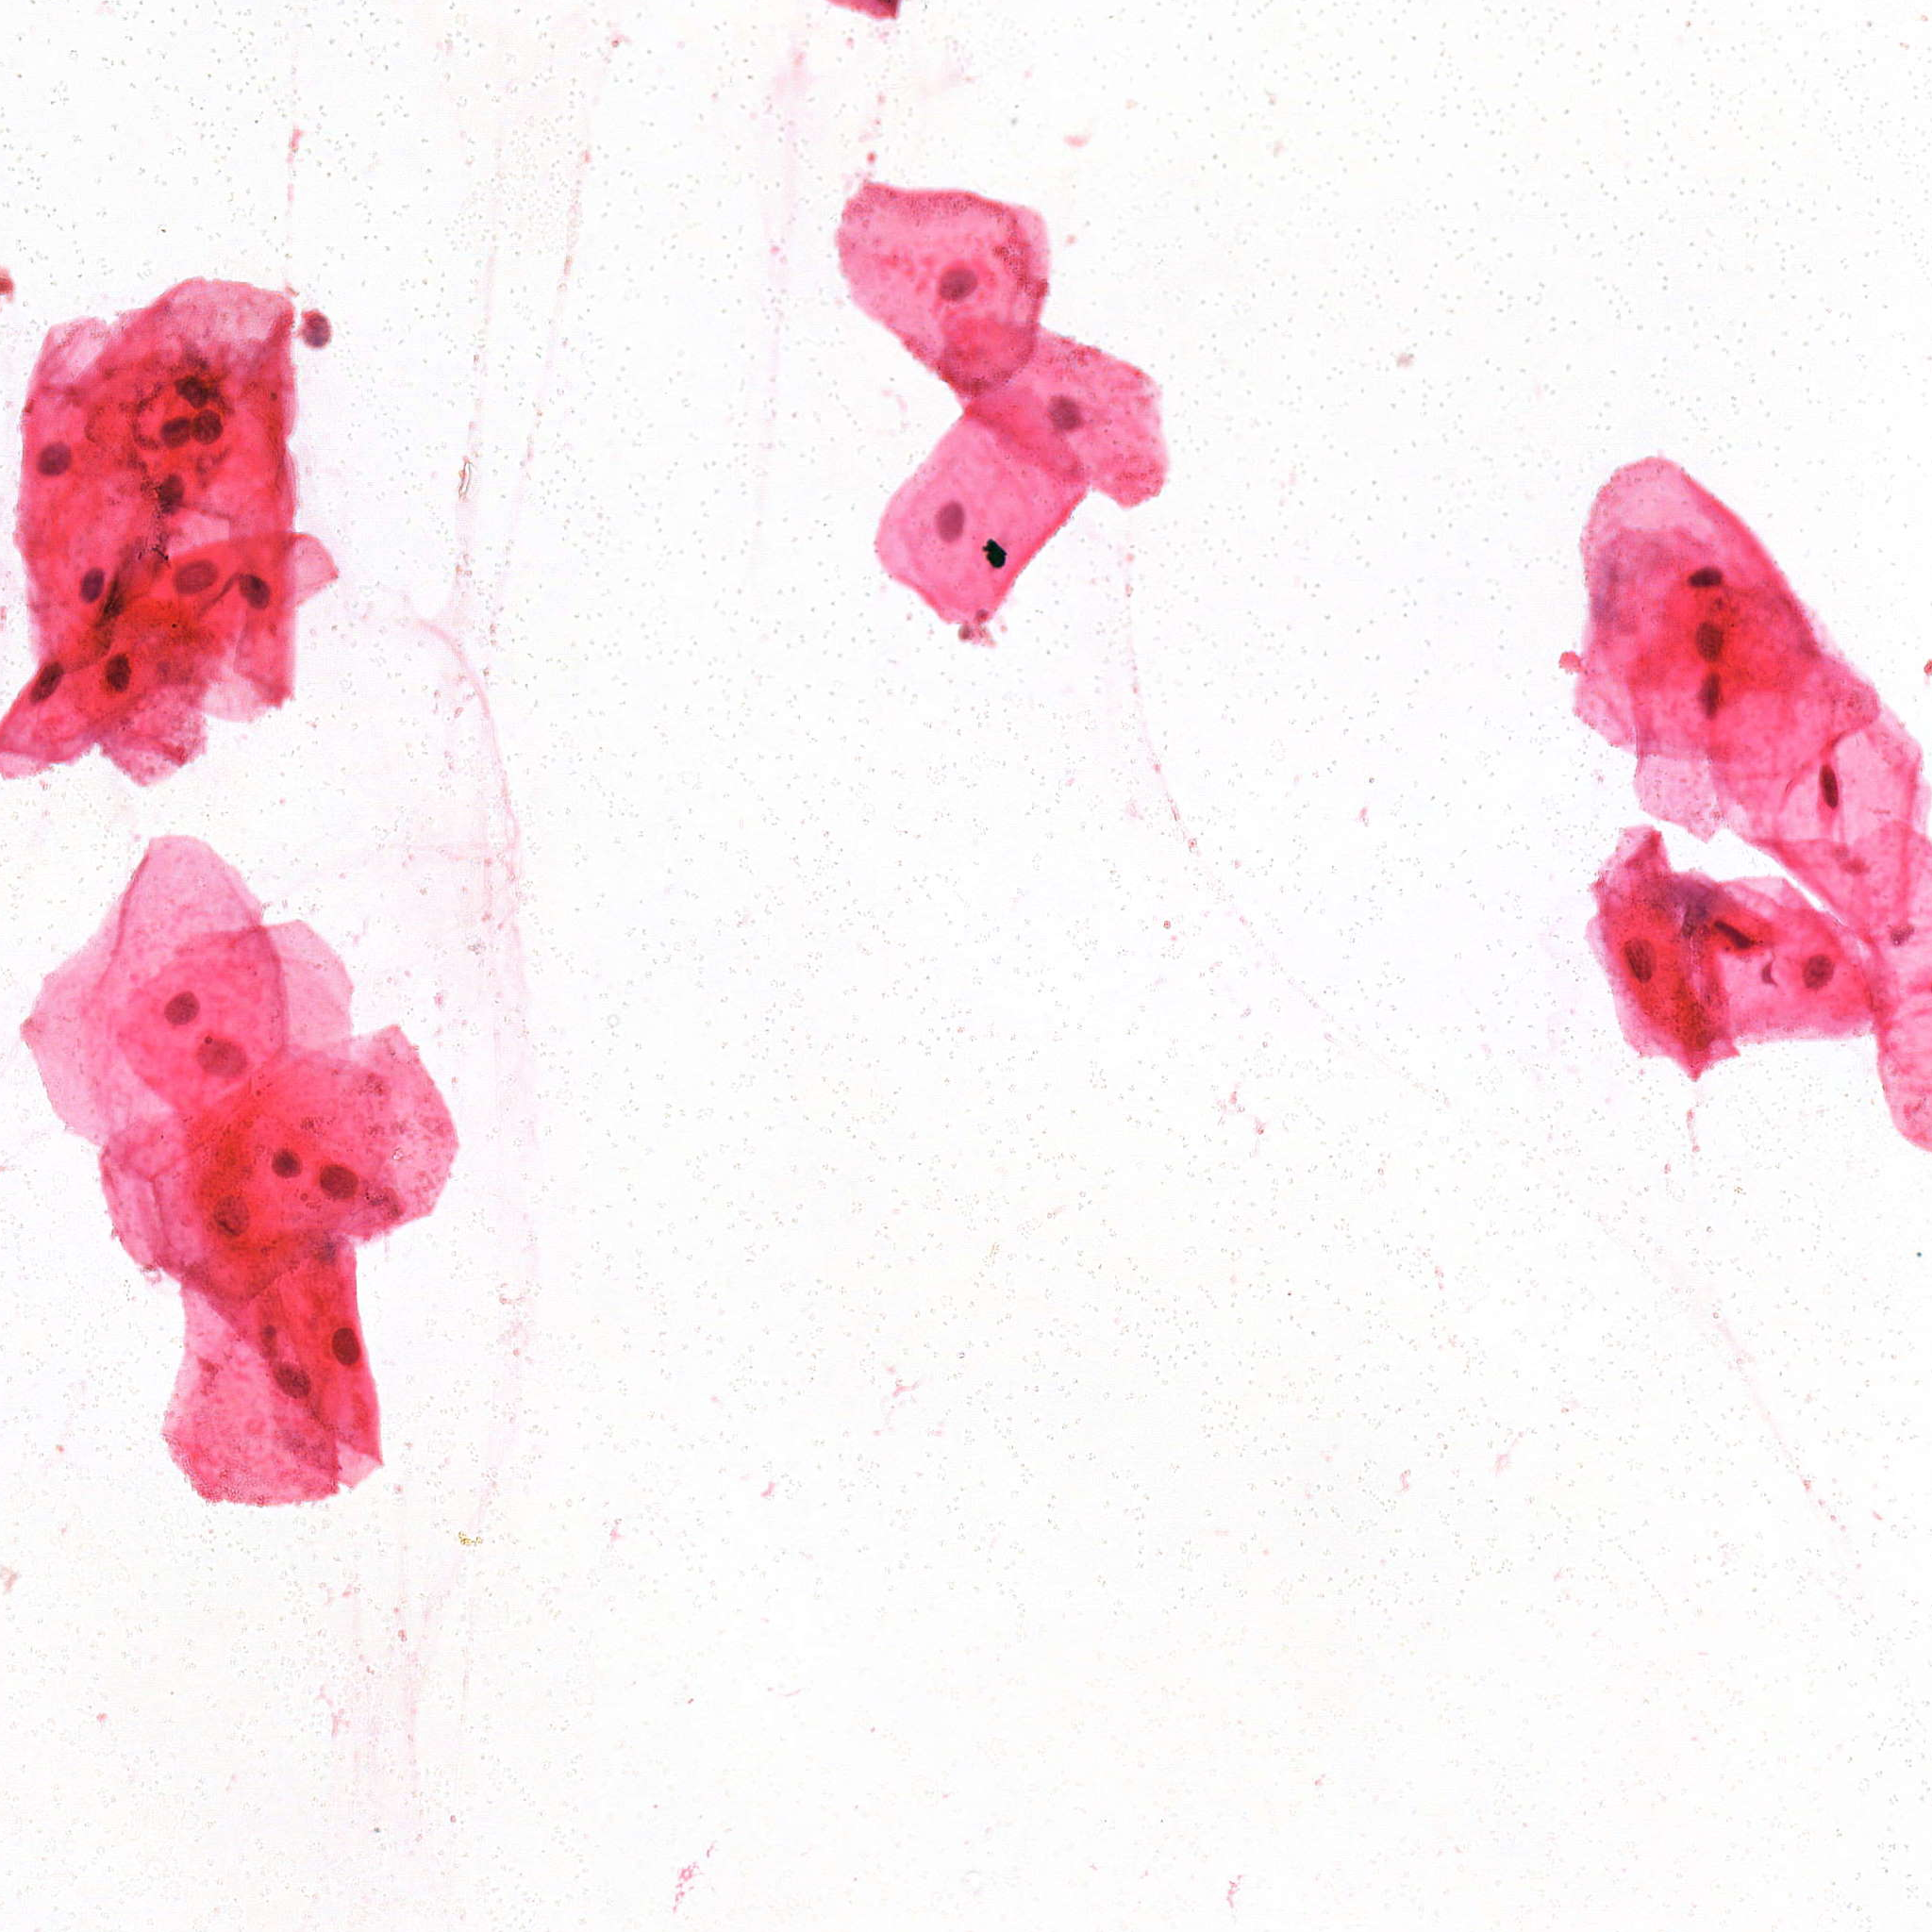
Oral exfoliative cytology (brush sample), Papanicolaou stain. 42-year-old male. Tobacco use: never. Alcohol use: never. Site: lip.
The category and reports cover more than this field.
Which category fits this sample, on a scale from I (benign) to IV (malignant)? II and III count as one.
Category I: normal or benign squamous epithelial cells, no cytological atypia.
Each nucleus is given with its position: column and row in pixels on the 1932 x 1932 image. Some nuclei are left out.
Nuclei: column 957, row 284; column 192, row 392; column 1067, row 413; column 208, row 428; column 175, row 433; column 54, row 458; column 172, row 493; column 950, row 521; column 195, row 577; column 1707, row 578; column 93, row 585; column 254, row 592; column 1708, row 641; column 119, row 673; column 46, row 682; column 1709, row 695; column 1829, row 787; column 1640, row 960; column 1818, row 972; column 181, row 1008; column 221, row 1058; column 287, row 1164; column 339, row 1181; column 232, row 1216; column 346, row 1345; column 291, row 1380
Original report on the patient: Normal.
Later read of this slide: NILM.